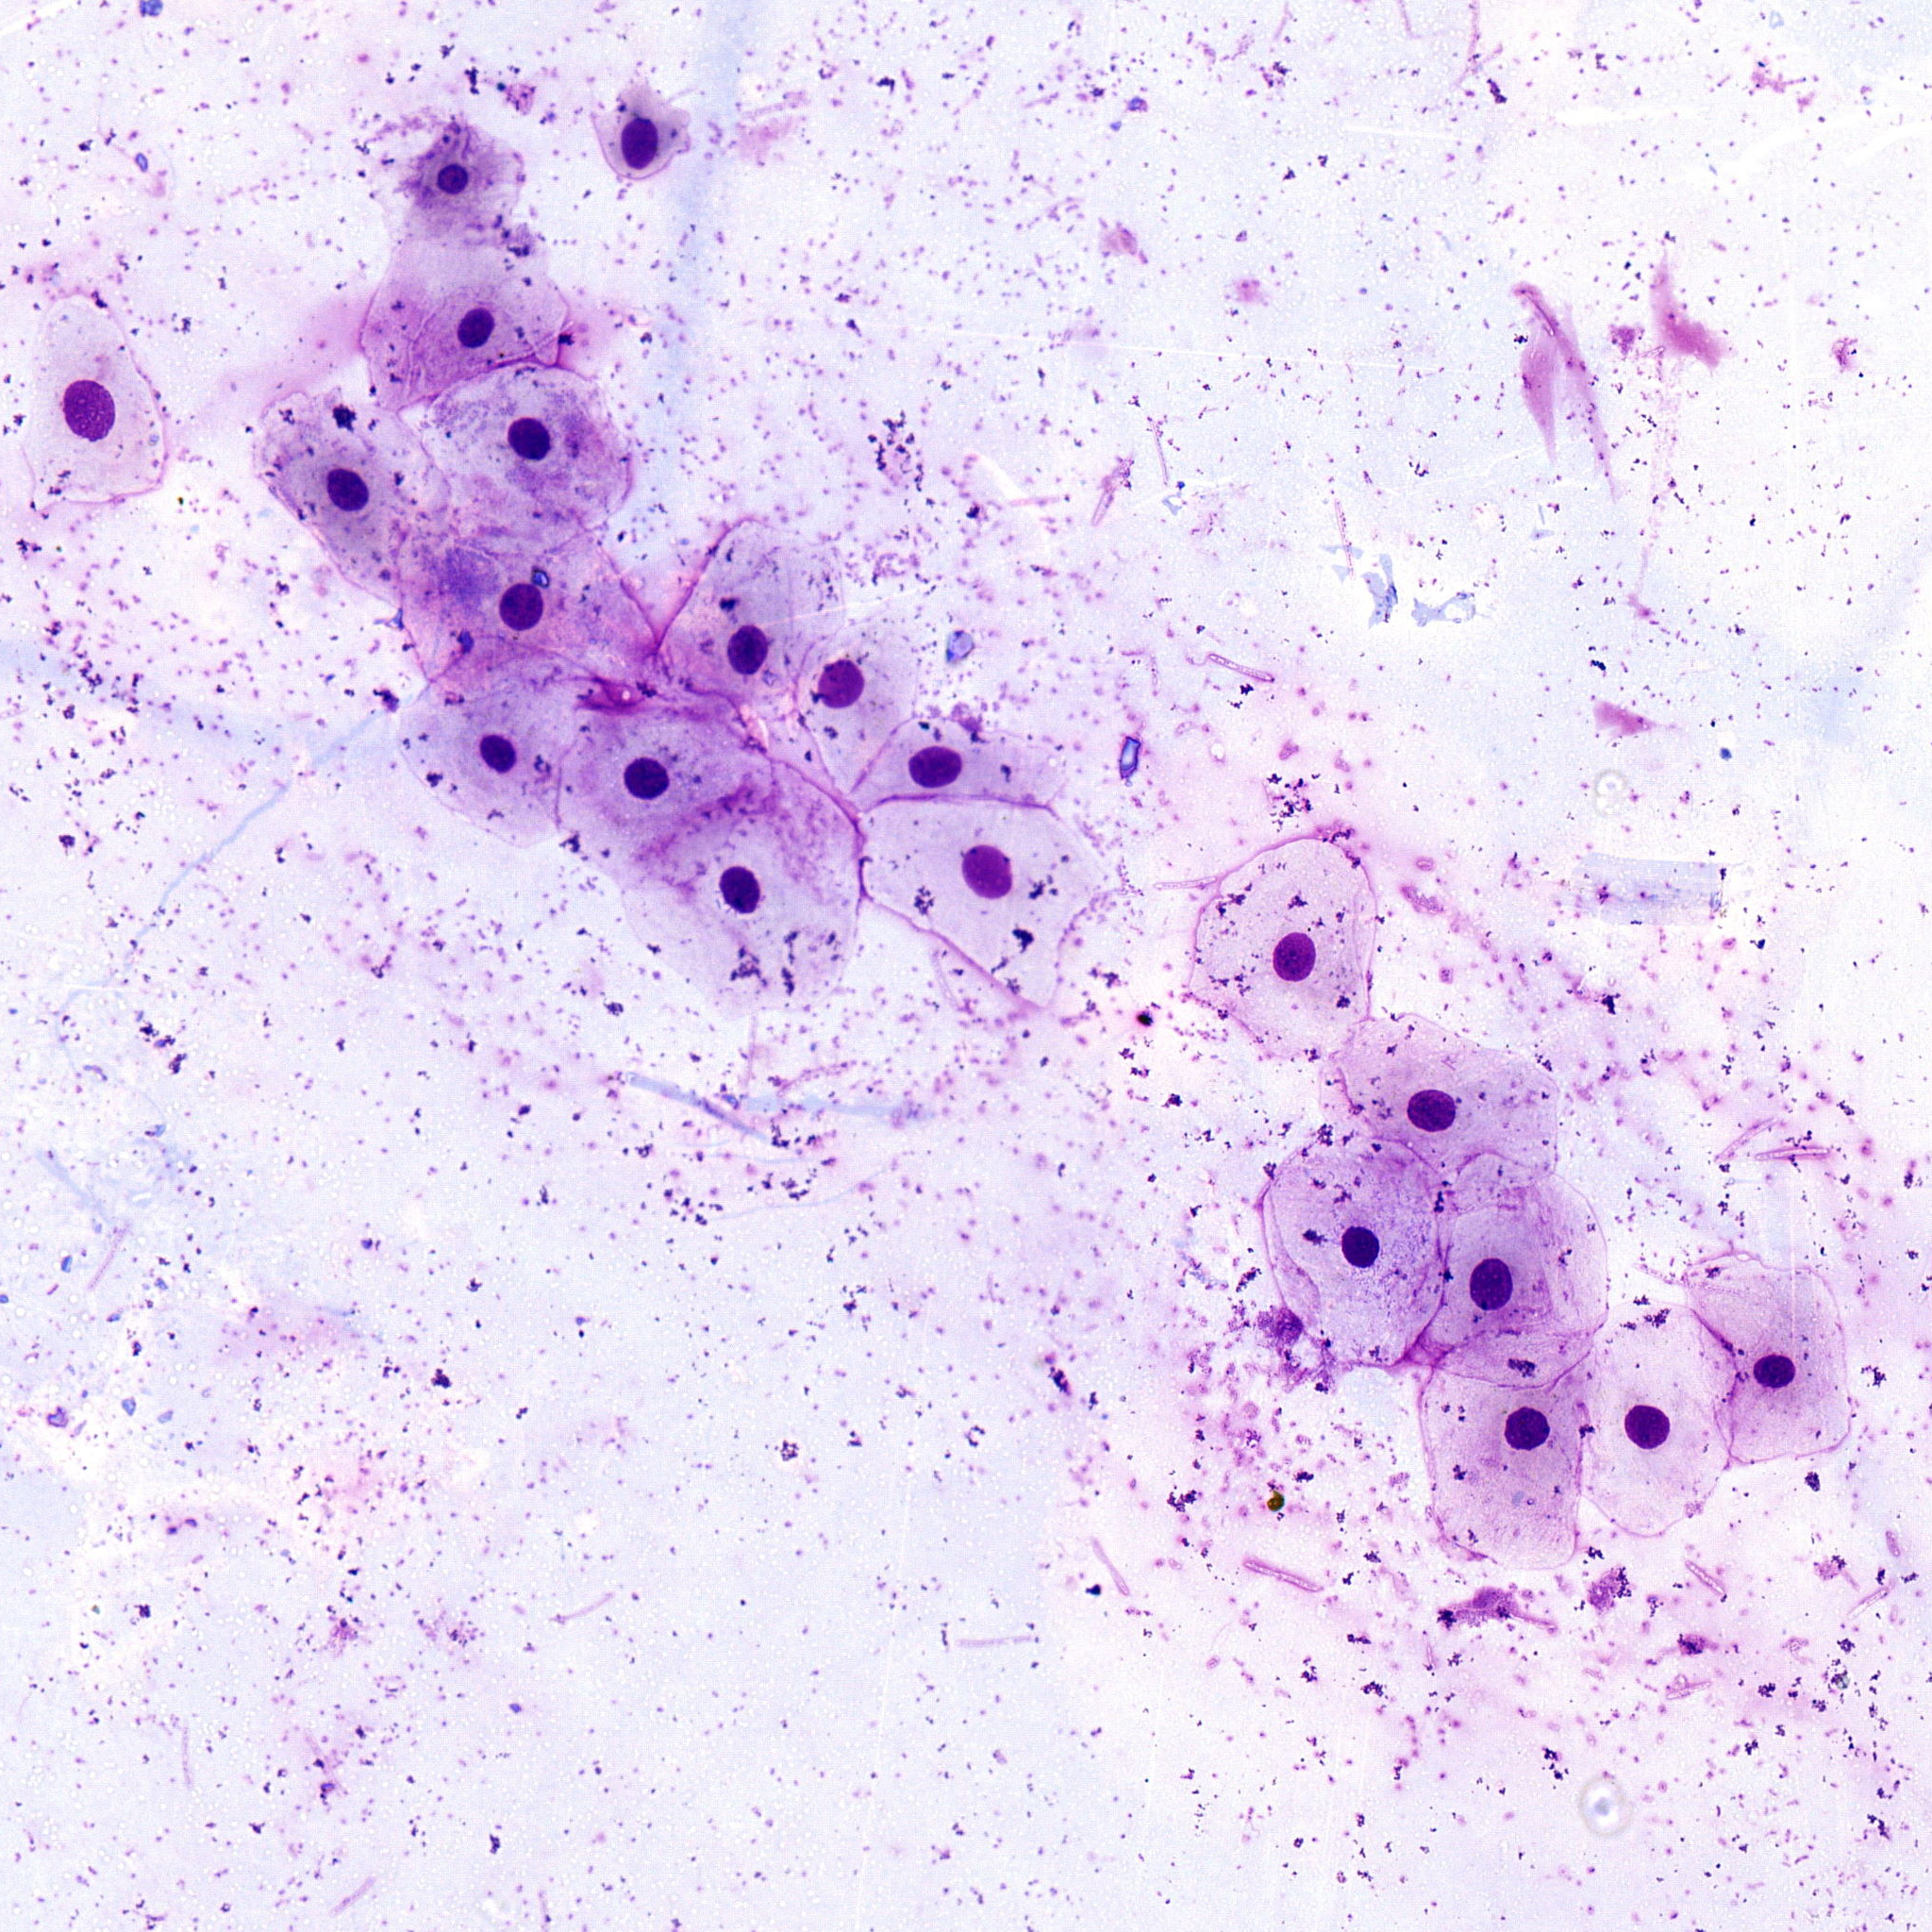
Brush smear from the mouth, MGG stain.
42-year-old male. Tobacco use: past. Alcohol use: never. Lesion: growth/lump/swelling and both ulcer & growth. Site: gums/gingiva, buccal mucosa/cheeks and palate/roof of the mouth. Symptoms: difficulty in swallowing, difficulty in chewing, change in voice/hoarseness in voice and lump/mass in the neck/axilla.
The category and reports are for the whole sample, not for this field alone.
The sample was graded category II or III on a scale from I to IV: mild changes up to atypical or suspicious cells, not definitely malignant.
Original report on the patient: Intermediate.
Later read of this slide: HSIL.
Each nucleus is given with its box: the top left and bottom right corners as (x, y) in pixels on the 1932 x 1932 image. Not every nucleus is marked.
Nuclei: (622, 118), (658, 169); (438, 166), (468, 192); (457, 308), (494, 347); (62, 381), (115, 441); (508, 417), (550, 459); (327, 469), (368, 512); (501, 583), (541, 631); (728, 625), (767, 675); (819, 659), (863, 708); (479, 735), (516, 773); (909, 747), (961, 787); (624, 757), (670, 798); (962, 844), (1012, 899); (720, 867), (759, 912); (1274, 932), (1316, 981); (1407, 1090), (1455, 1132); (1341, 1227), (1379, 1267); (1469, 1257), (1513, 1310); (1754, 1355), (1795, 1388); (1624, 1405), (1670, 1448); (1505, 1407), (1549, 1449)